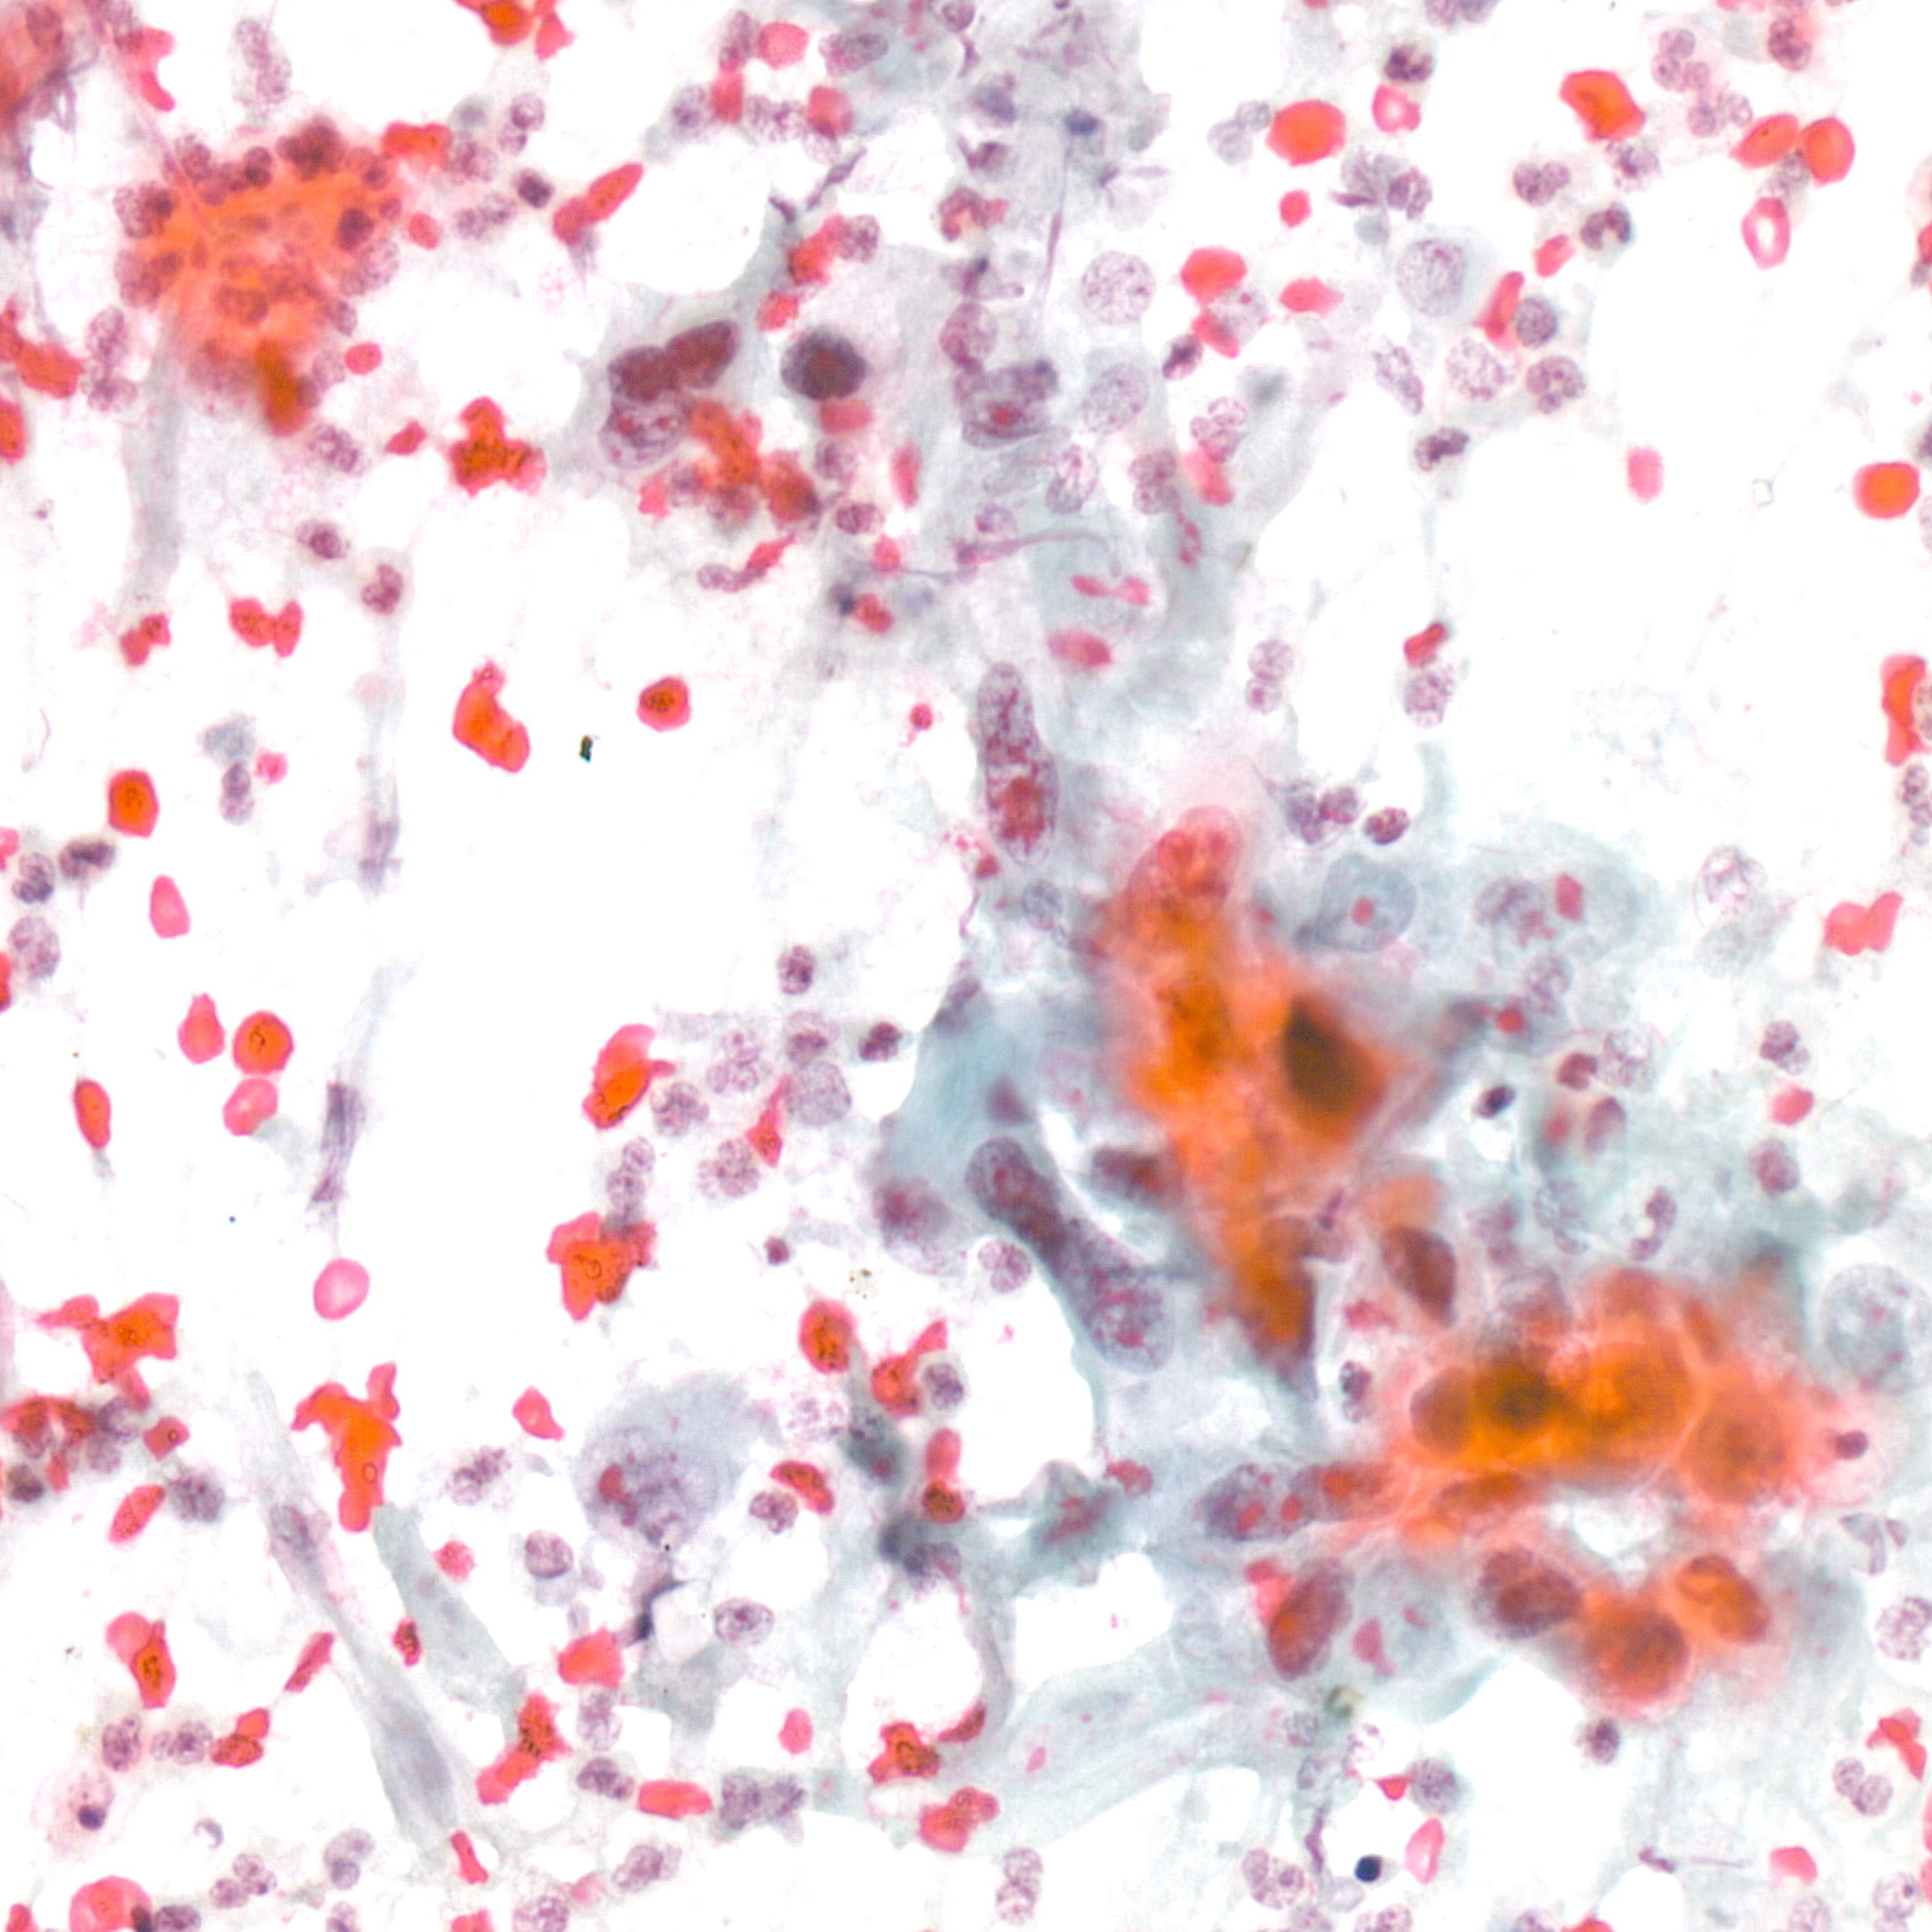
Oral brush cytology, Papanicolaou stain.
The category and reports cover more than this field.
Cytological category of the sample: IV of IV, malignant cells.
Patient's initial cytology report: Squamous cell carcinoma.
Review of this slide: Cell scant, binucleation, crumpled chromatin visible; SCC.
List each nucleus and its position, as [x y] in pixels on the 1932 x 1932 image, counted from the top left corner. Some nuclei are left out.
Nuclei: [1428 276]; [1116 290]; [968 338]; [825 366]; [1476 370]; [1117 400]; [1007 405]; [645 433]; [1074 481]; [1366 903]; [1021 1198]; [1118 1297]; [1307 1622]